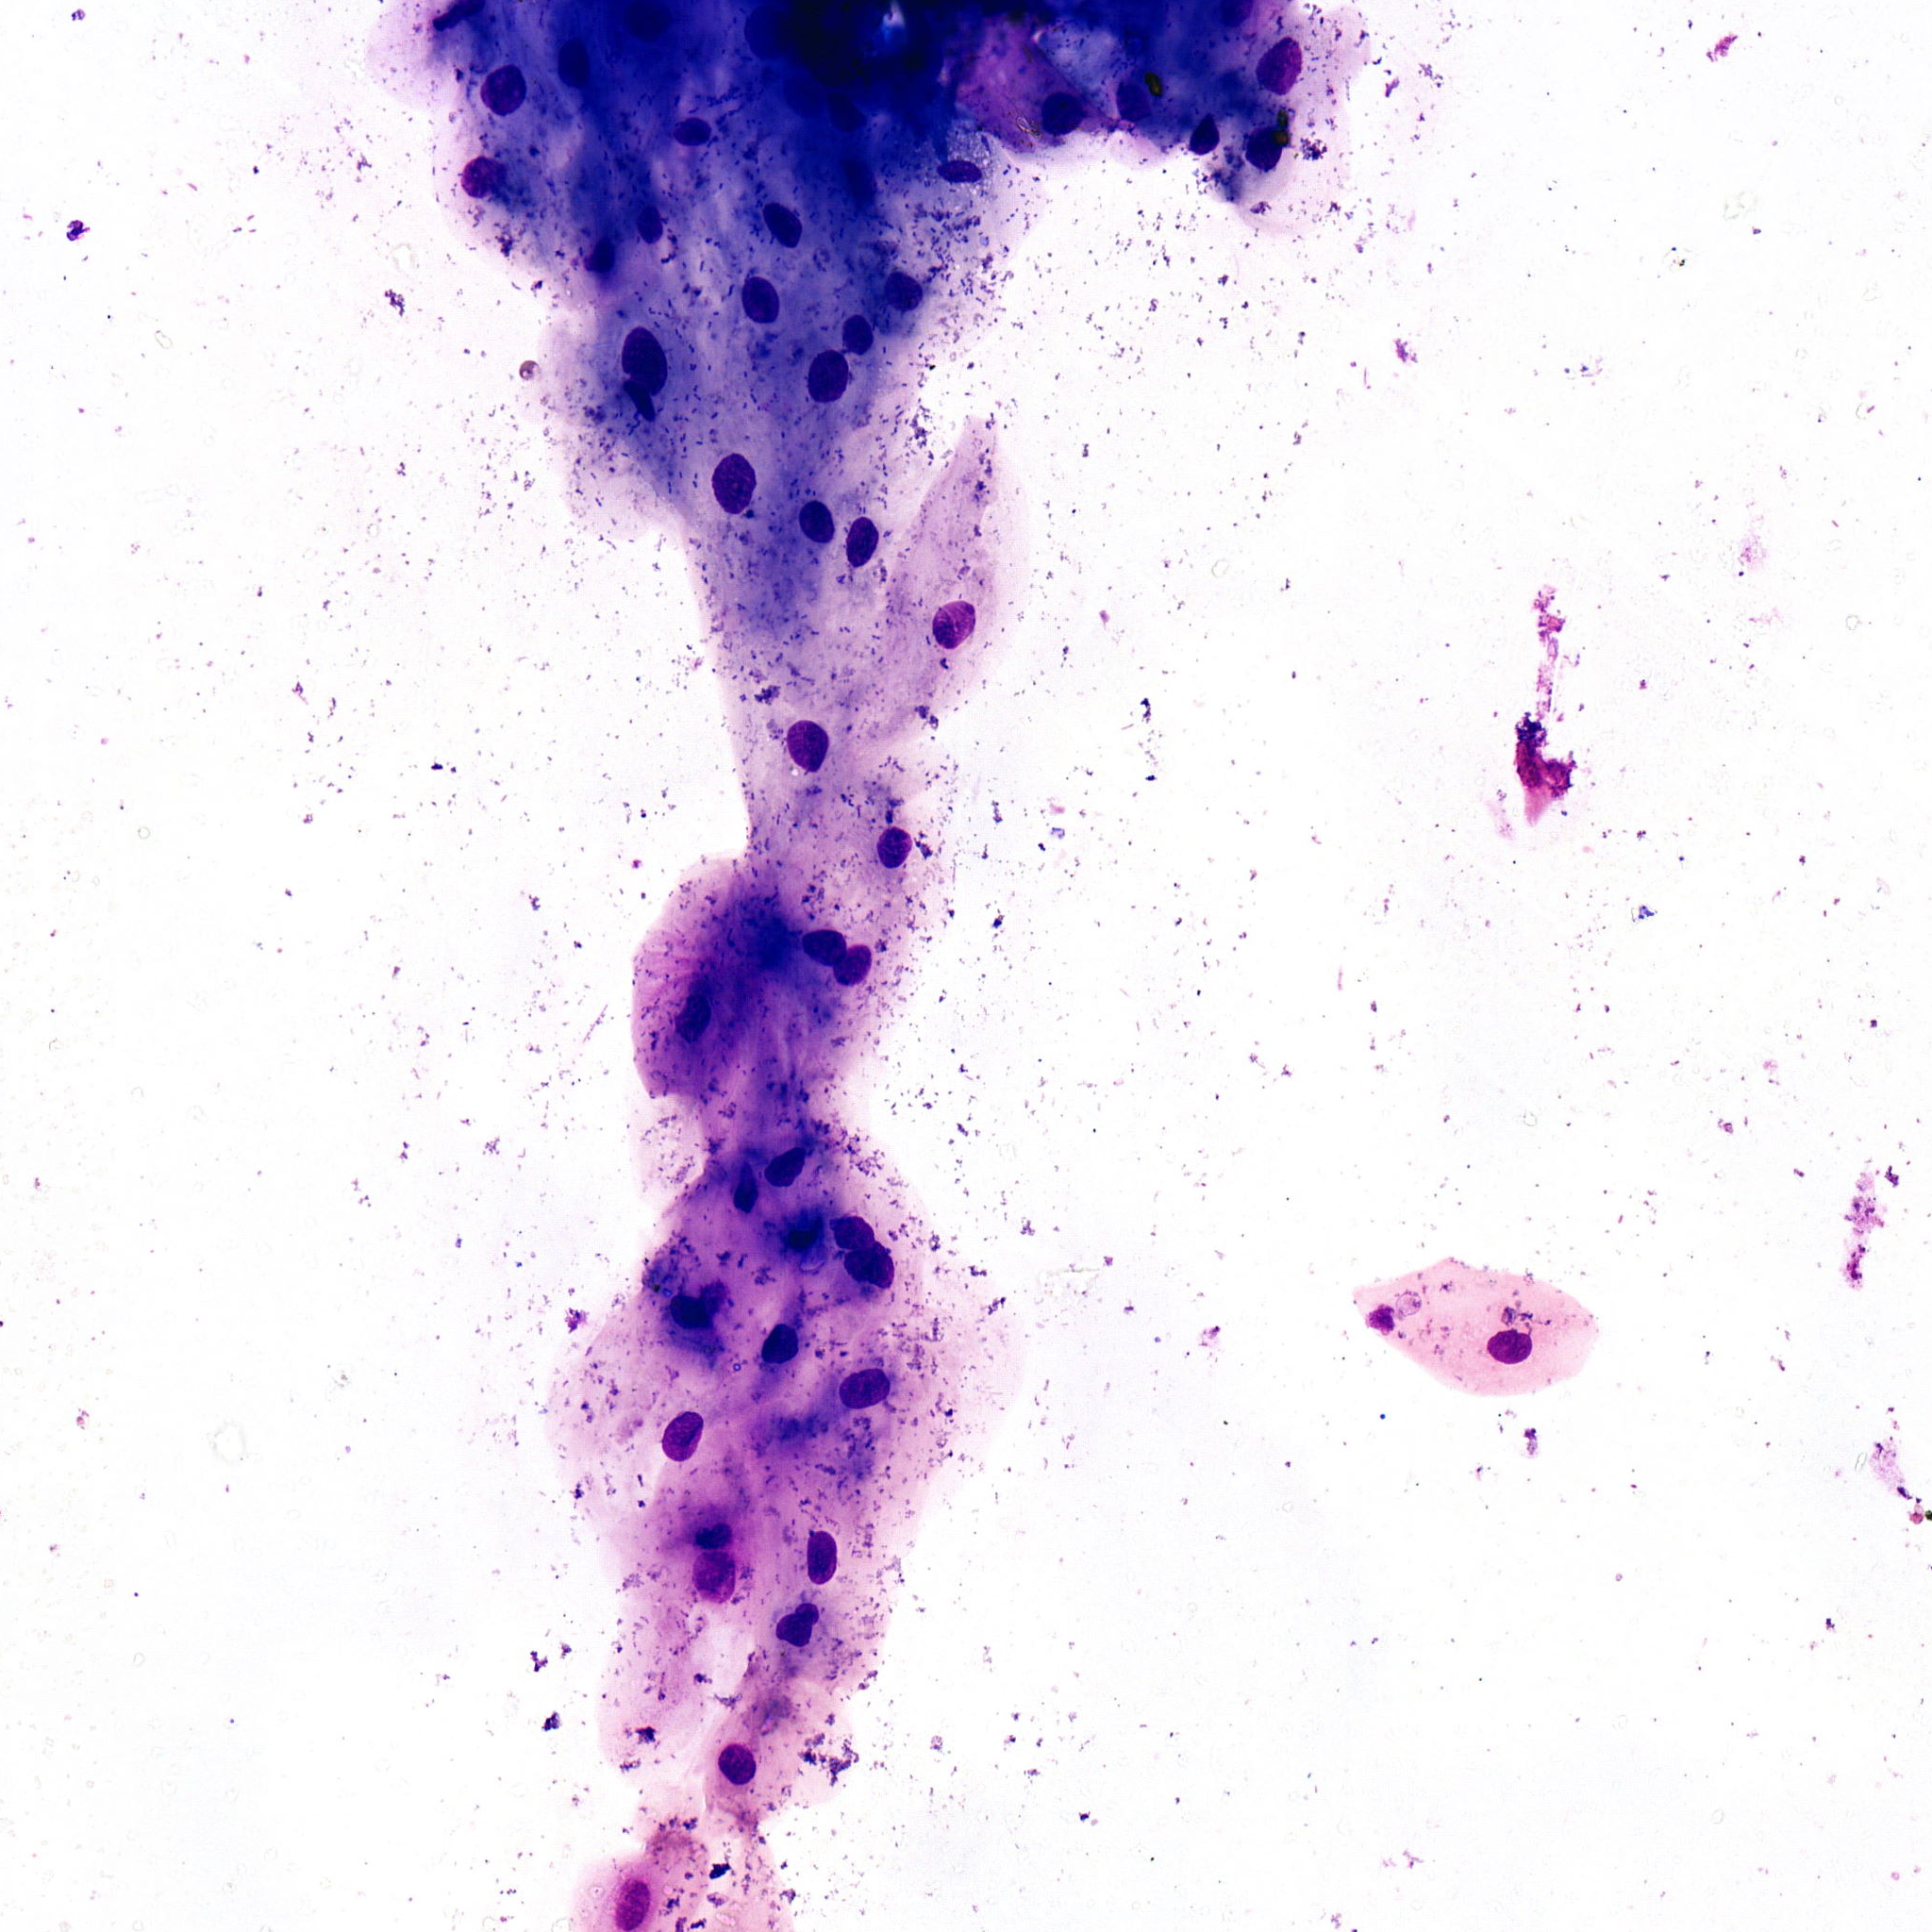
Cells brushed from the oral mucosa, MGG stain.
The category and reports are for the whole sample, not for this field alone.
The sample was graded category I on a scale from I to IV: normal or benign squamous epithelial cells, no cytological atypia.
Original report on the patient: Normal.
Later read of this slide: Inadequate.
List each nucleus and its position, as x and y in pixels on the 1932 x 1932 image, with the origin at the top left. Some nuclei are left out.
Nuclei: x=648, y=20; x=766, y=33; x=574, y=64; x=1280, y=66; x=503, y=90; x=1134, y=101; x=1062, y=115; x=691, y=131; x=1204, y=134; x=1263, y=149; x=483, y=177; x=650, y=224; x=782, y=225; x=904, y=290; x=760, y=299; x=859, y=334; x=645, y=360; x=829, y=376; x=733, y=483; x=816, y=521; x=862, y=542; x=955, y=625; x=807, y=746; x=895, y=847; x=824, y=948; x=853, y=965; x=692, y=1016; x=784, y=1168; x=854, y=1233; x=869, y=1266; x=692, y=1314; x=779, y=1344; x=1509, y=1346; x=865, y=1388; x=682, y=1436; x=713, y=1536; x=822, y=1557; x=714, y=1577; x=797, y=1624; x=736, y=1764; x=632, y=1904